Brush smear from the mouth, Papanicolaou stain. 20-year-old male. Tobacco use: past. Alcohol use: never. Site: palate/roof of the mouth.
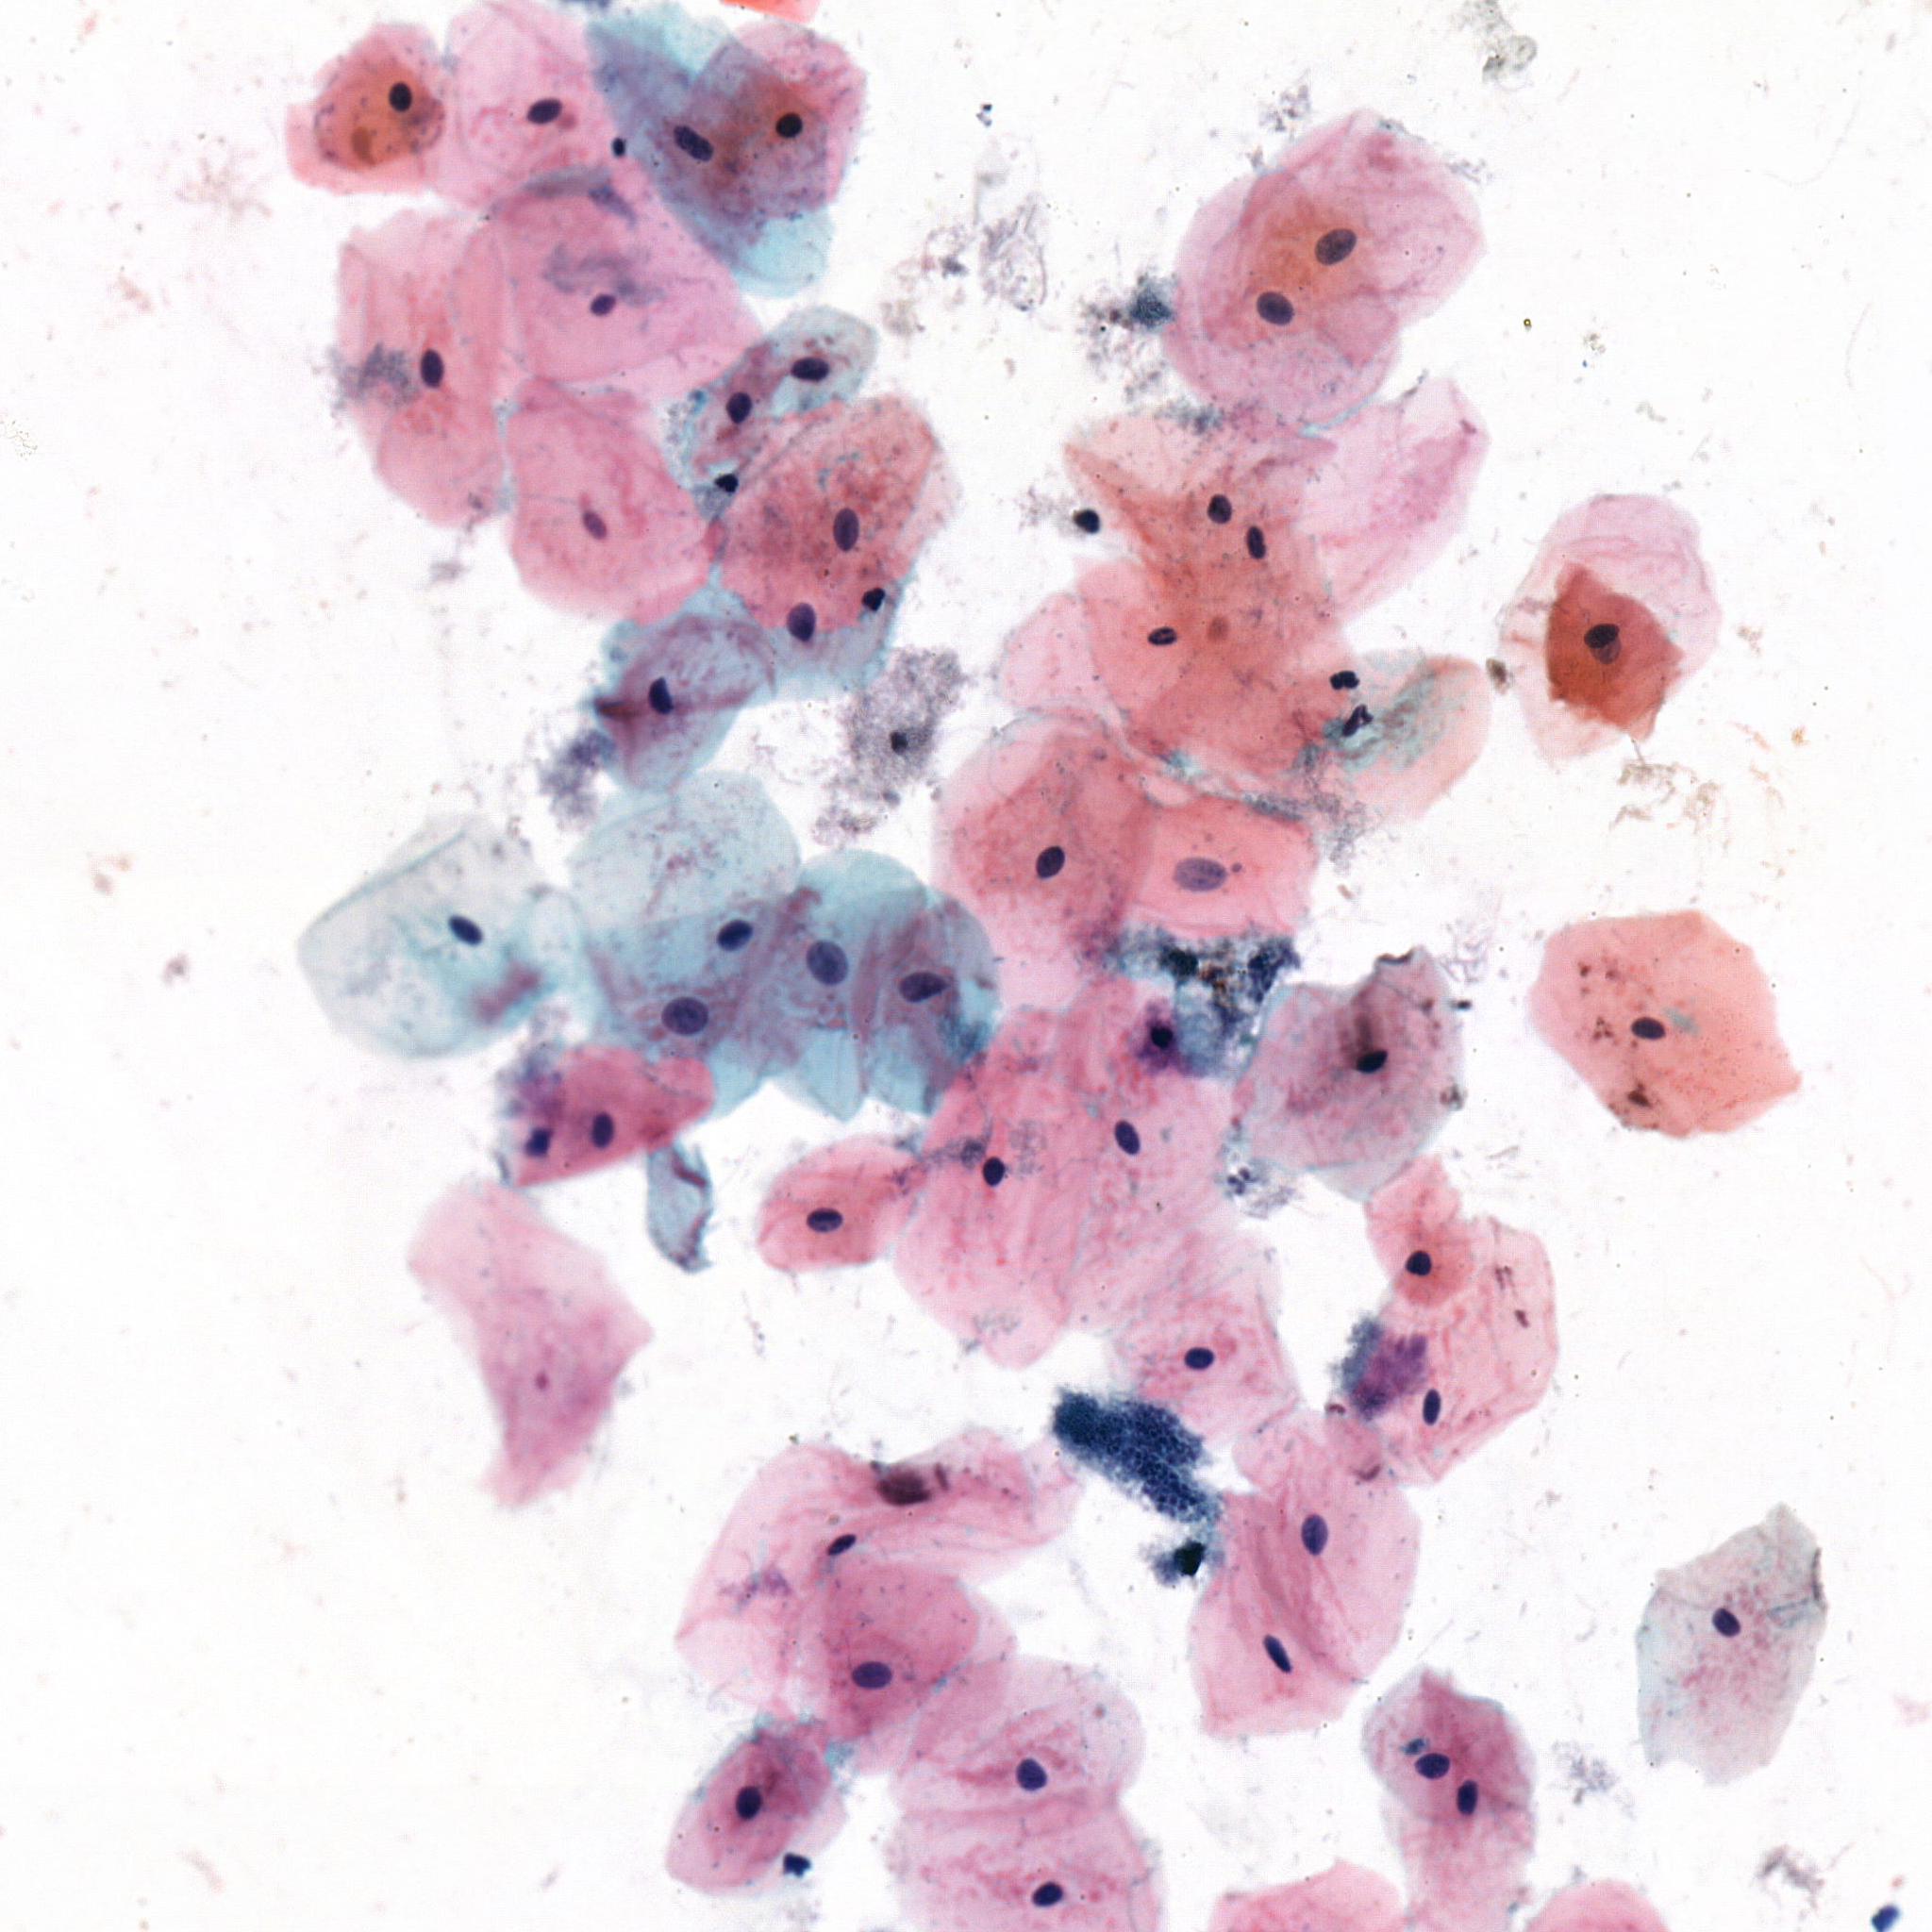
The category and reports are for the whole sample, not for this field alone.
The sample was graded category I on a scale from I to IV: normal or benign squamous epithelial cells, no cytological atypia.
First report, for the patient: Normal.
Second report, for this slide: NILM.
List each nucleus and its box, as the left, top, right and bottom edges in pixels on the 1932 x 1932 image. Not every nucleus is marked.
Nuclei: left=388, top=81, right=411, bottom=111; left=525, top=98, right=561, bottom=124; left=774, top=112, right=802, bottom=138; left=672, top=125, right=712, bottom=161; left=1314, top=227, right=1356, bottom=264; left=591, top=295, right=616, bottom=315; left=1255, top=291, right=1293, bottom=325; left=419, top=348, right=443, bottom=387; left=789, top=357, right=828, bottom=381; left=725, top=391, right=751, bottom=423; left=1207, top=493, right=1232, bottom=524; left=580, top=508, right=607, bottom=540; left=832, top=508, right=859, bottom=551; left=1245, top=525, right=1266, bottom=558; left=785, top=602, right=815, bottom=641; left=1146, top=625, right=1176, bottom=644; left=1583, top=624, right=1617, bottom=648; left=647, top=676, right=673, bottom=713; left=1035, top=845, right=1064, bottom=878; left=1174, top=858, right=1227, bottom=891; left=450, top=916, right=482, bottom=945; left=716, top=919, right=752, bottom=951; left=805, top=941, right=847, bottom=984; left=1164, top=947, right=1197, bottom=977; left=897, top=971, right=950, bottom=1002; left=660, top=995, right=708, bottom=1035; left=1630, top=1016, right=1666, bottom=1038; left=1148, top=1024, right=1173, bottom=1048; left=1354, top=1050, right=1387, bottom=1073; left=590, top=1111, right=613, bottom=1146; left=1113, top=1120, right=1140, bottom=1155; left=981, top=1156, right=1008, bottom=1187; left=805, top=1207, right=843, bottom=1232; left=1404, top=1250, right=1431, bottom=1275; left=1182, top=1345, right=1216, bottom=1370; left=1422, top=1388, right=1441, bottom=1424; left=1301, top=1514, right=1327, bottom=1554; left=827, top=1534, right=856, bottom=1556; left=1711, top=1607, right=1740, bottom=1636; left=1263, top=1635, right=1291, bottom=1673; left=851, top=1661, right=891, bottom=1689; left=1414, top=1753, right=1449, bottom=1778; left=1015, top=1757, right=1047, bottom=1790; left=1457, top=1779, right=1477, bottom=1814; left=735, top=1785, right=761, bottom=1819; left=1031, top=1881, right=1062, bottom=1906